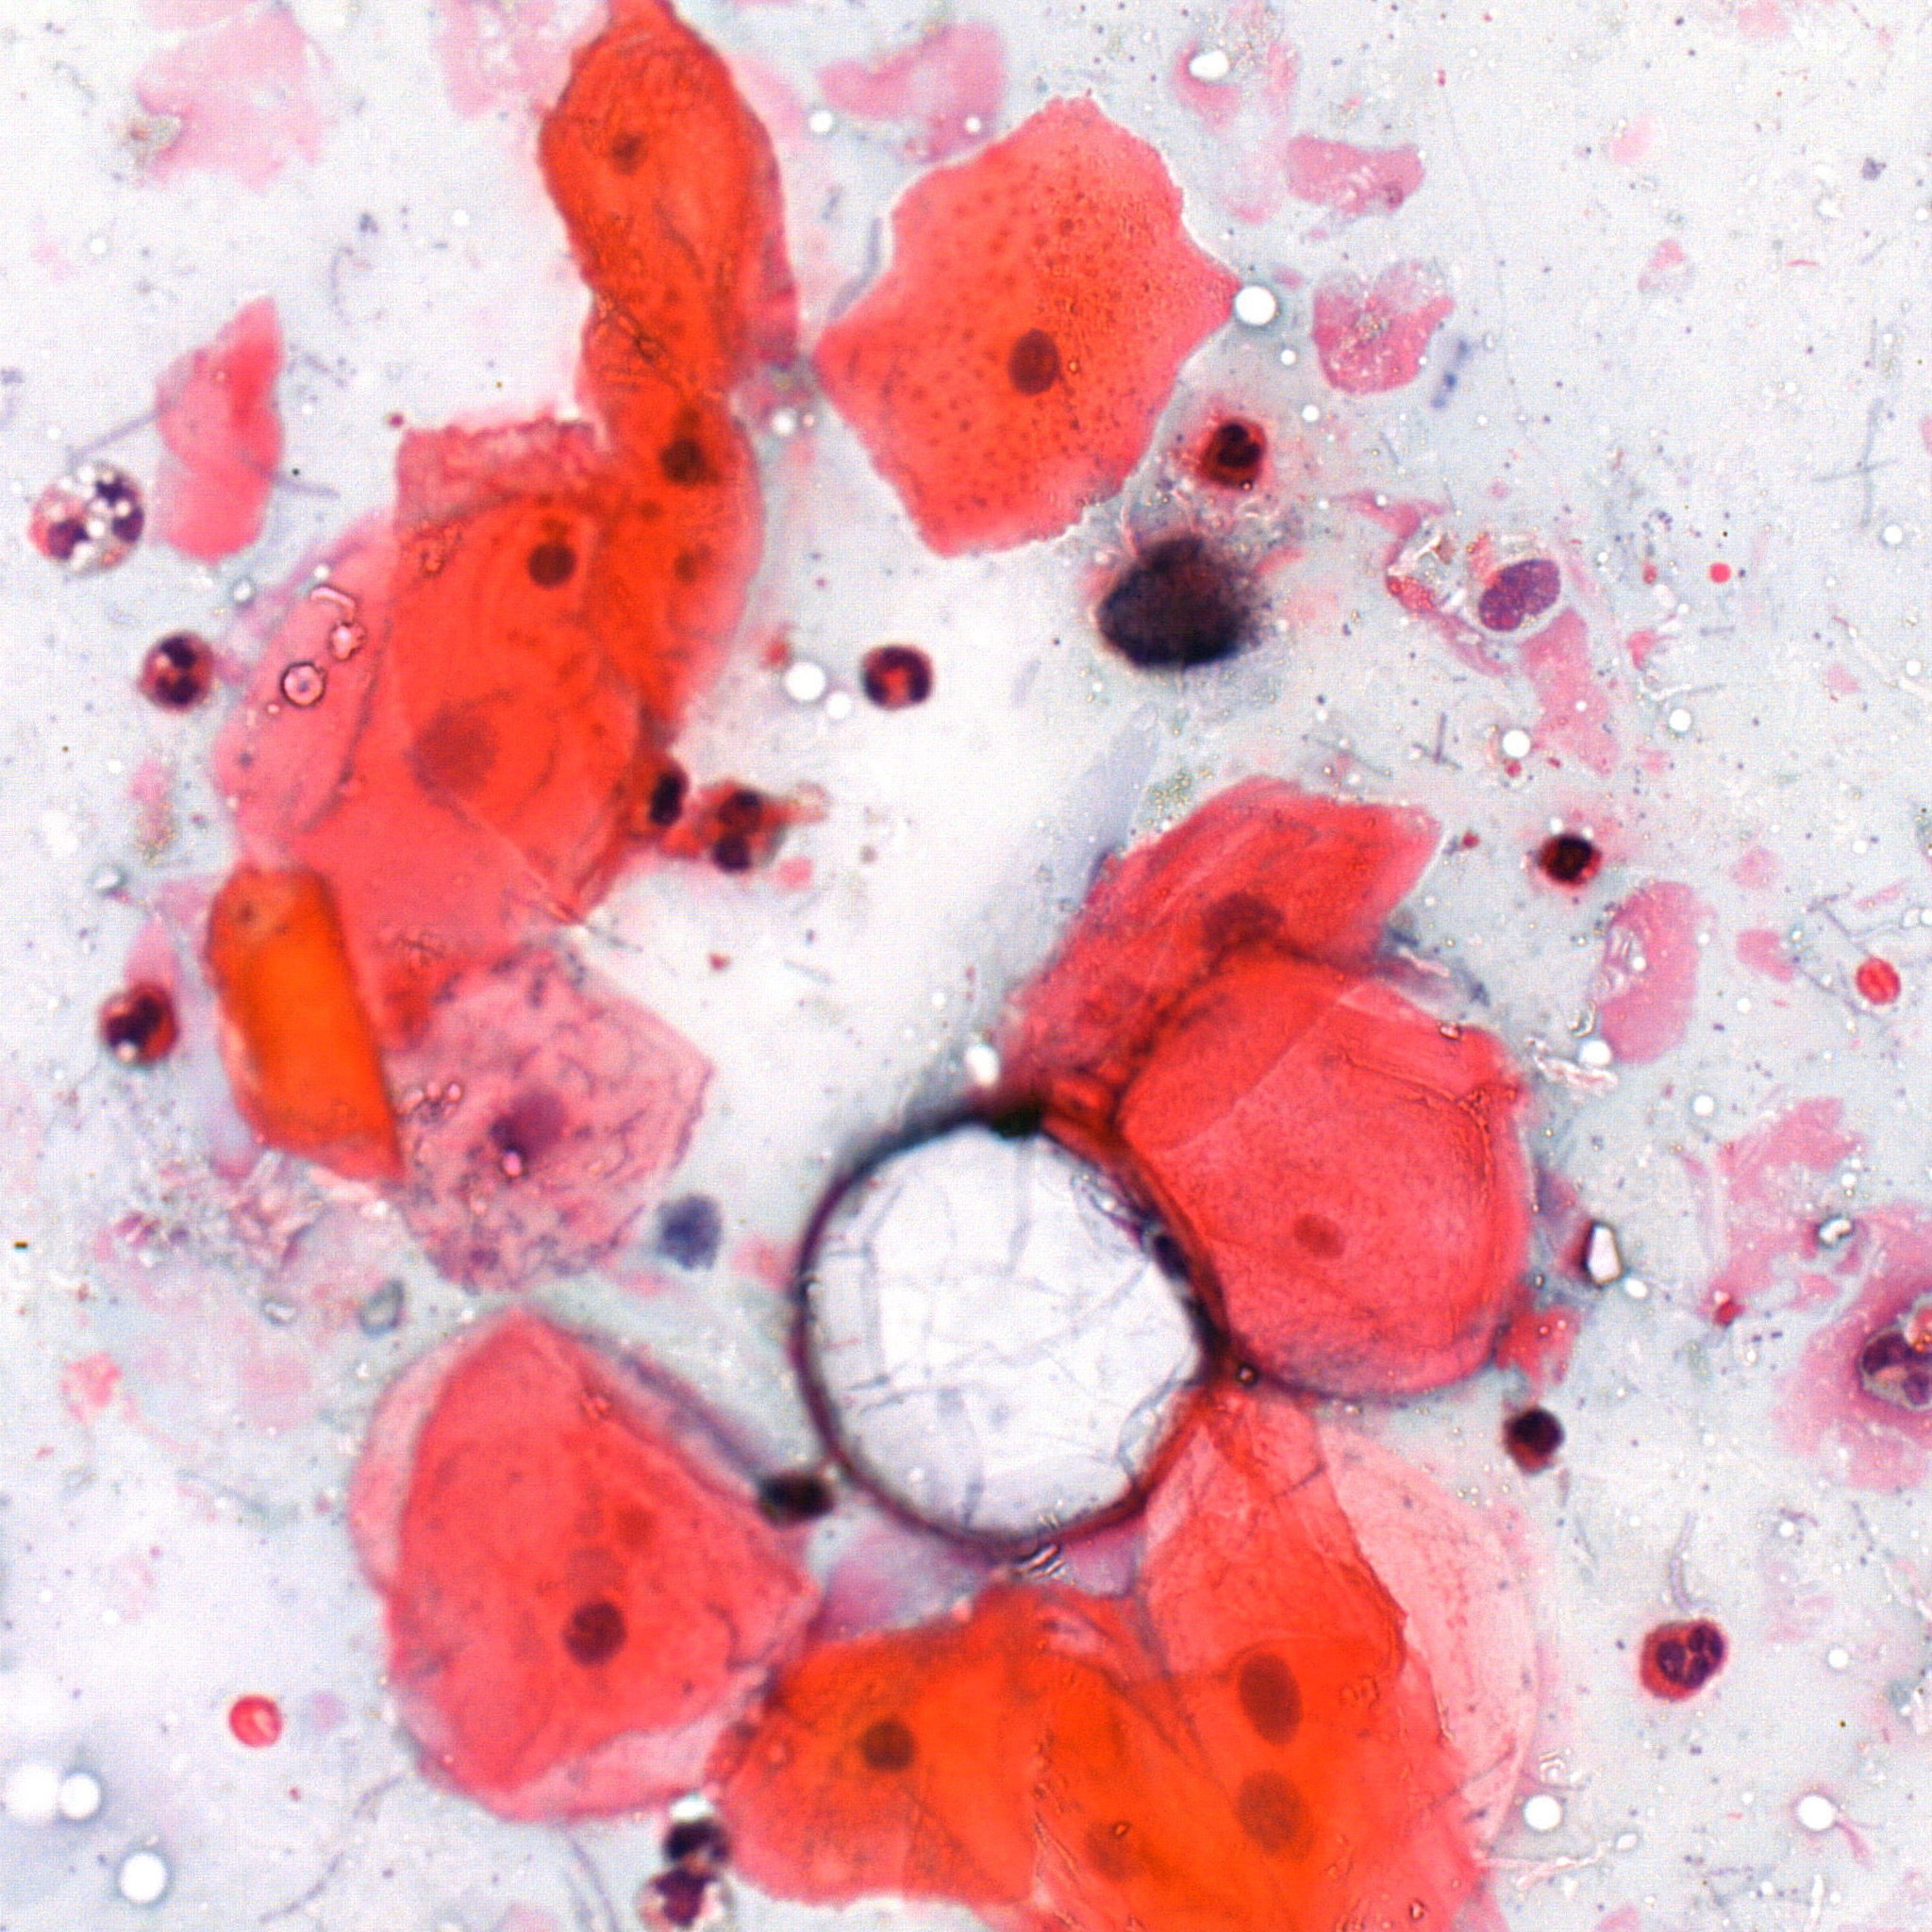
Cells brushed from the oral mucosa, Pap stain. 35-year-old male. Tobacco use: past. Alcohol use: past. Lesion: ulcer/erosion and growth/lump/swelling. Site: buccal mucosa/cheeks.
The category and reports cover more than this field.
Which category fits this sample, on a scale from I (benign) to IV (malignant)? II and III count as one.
Category I: benign squamous cells without atypia.
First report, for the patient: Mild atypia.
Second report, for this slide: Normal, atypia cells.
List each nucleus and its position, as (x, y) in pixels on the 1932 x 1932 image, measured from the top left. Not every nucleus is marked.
Nuclei: (628, 155); (1034, 362); (682, 462); (552, 564); (455, 752); (1243, 920); (530, 1125); (1322, 1237); (595, 1632); (1268, 1698); (887, 1745); (1271, 1810)